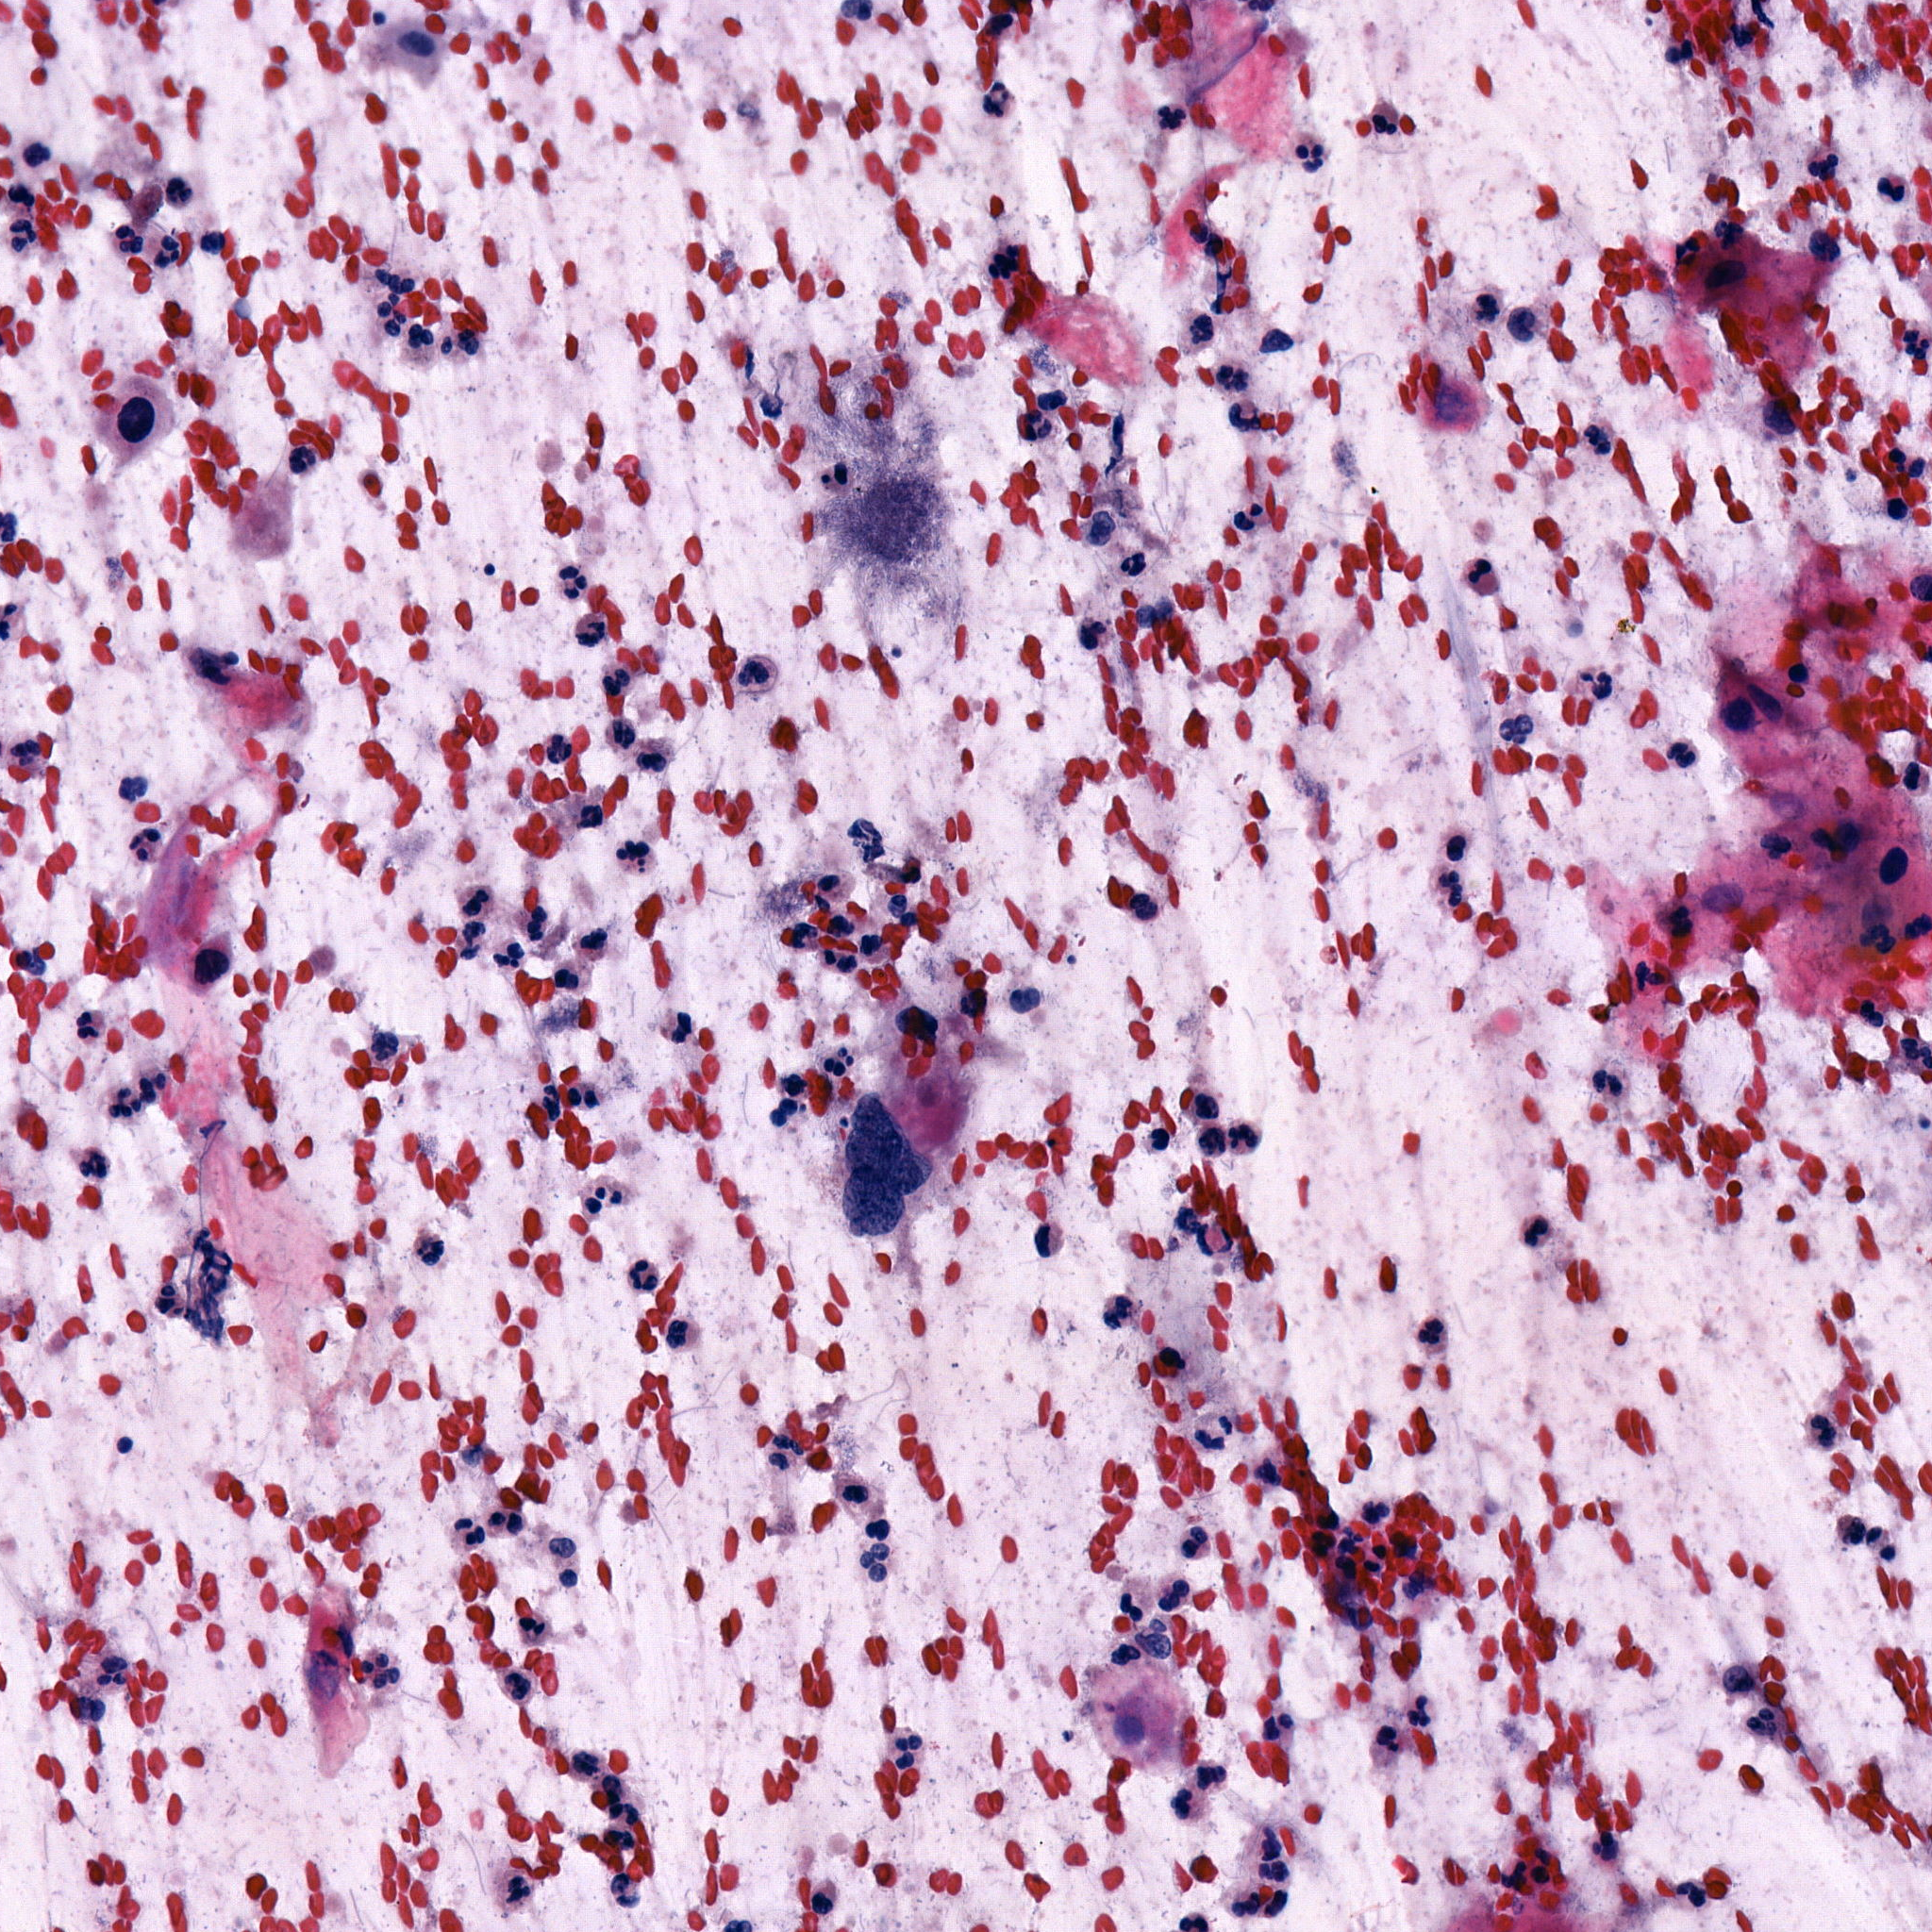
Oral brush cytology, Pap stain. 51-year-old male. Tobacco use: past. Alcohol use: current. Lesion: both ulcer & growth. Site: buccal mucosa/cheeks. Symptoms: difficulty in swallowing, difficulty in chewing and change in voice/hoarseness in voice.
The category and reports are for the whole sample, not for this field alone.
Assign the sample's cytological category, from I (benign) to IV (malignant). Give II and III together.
Category IV: malignant cells with marked atypia.
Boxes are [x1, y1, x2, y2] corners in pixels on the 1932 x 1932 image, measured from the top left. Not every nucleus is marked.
Nuclei: [396, 30, 435, 57]; [1704, 259, 1746, 288]; [117, 396, 154, 442]; [1720, 696, 1758, 734]; [1768, 792, 1806, 822]; [1838, 823, 1861, 851]; [1703, 884, 1742, 911]; [1861, 894, 1891, 929]; [194, 949, 229, 984]; [895, 1006, 938, 1039]; [1115, 1716, 1142, 1744]
Original report on the patient: Squamous cell carcinoma.
Later read of this slide: SCC.